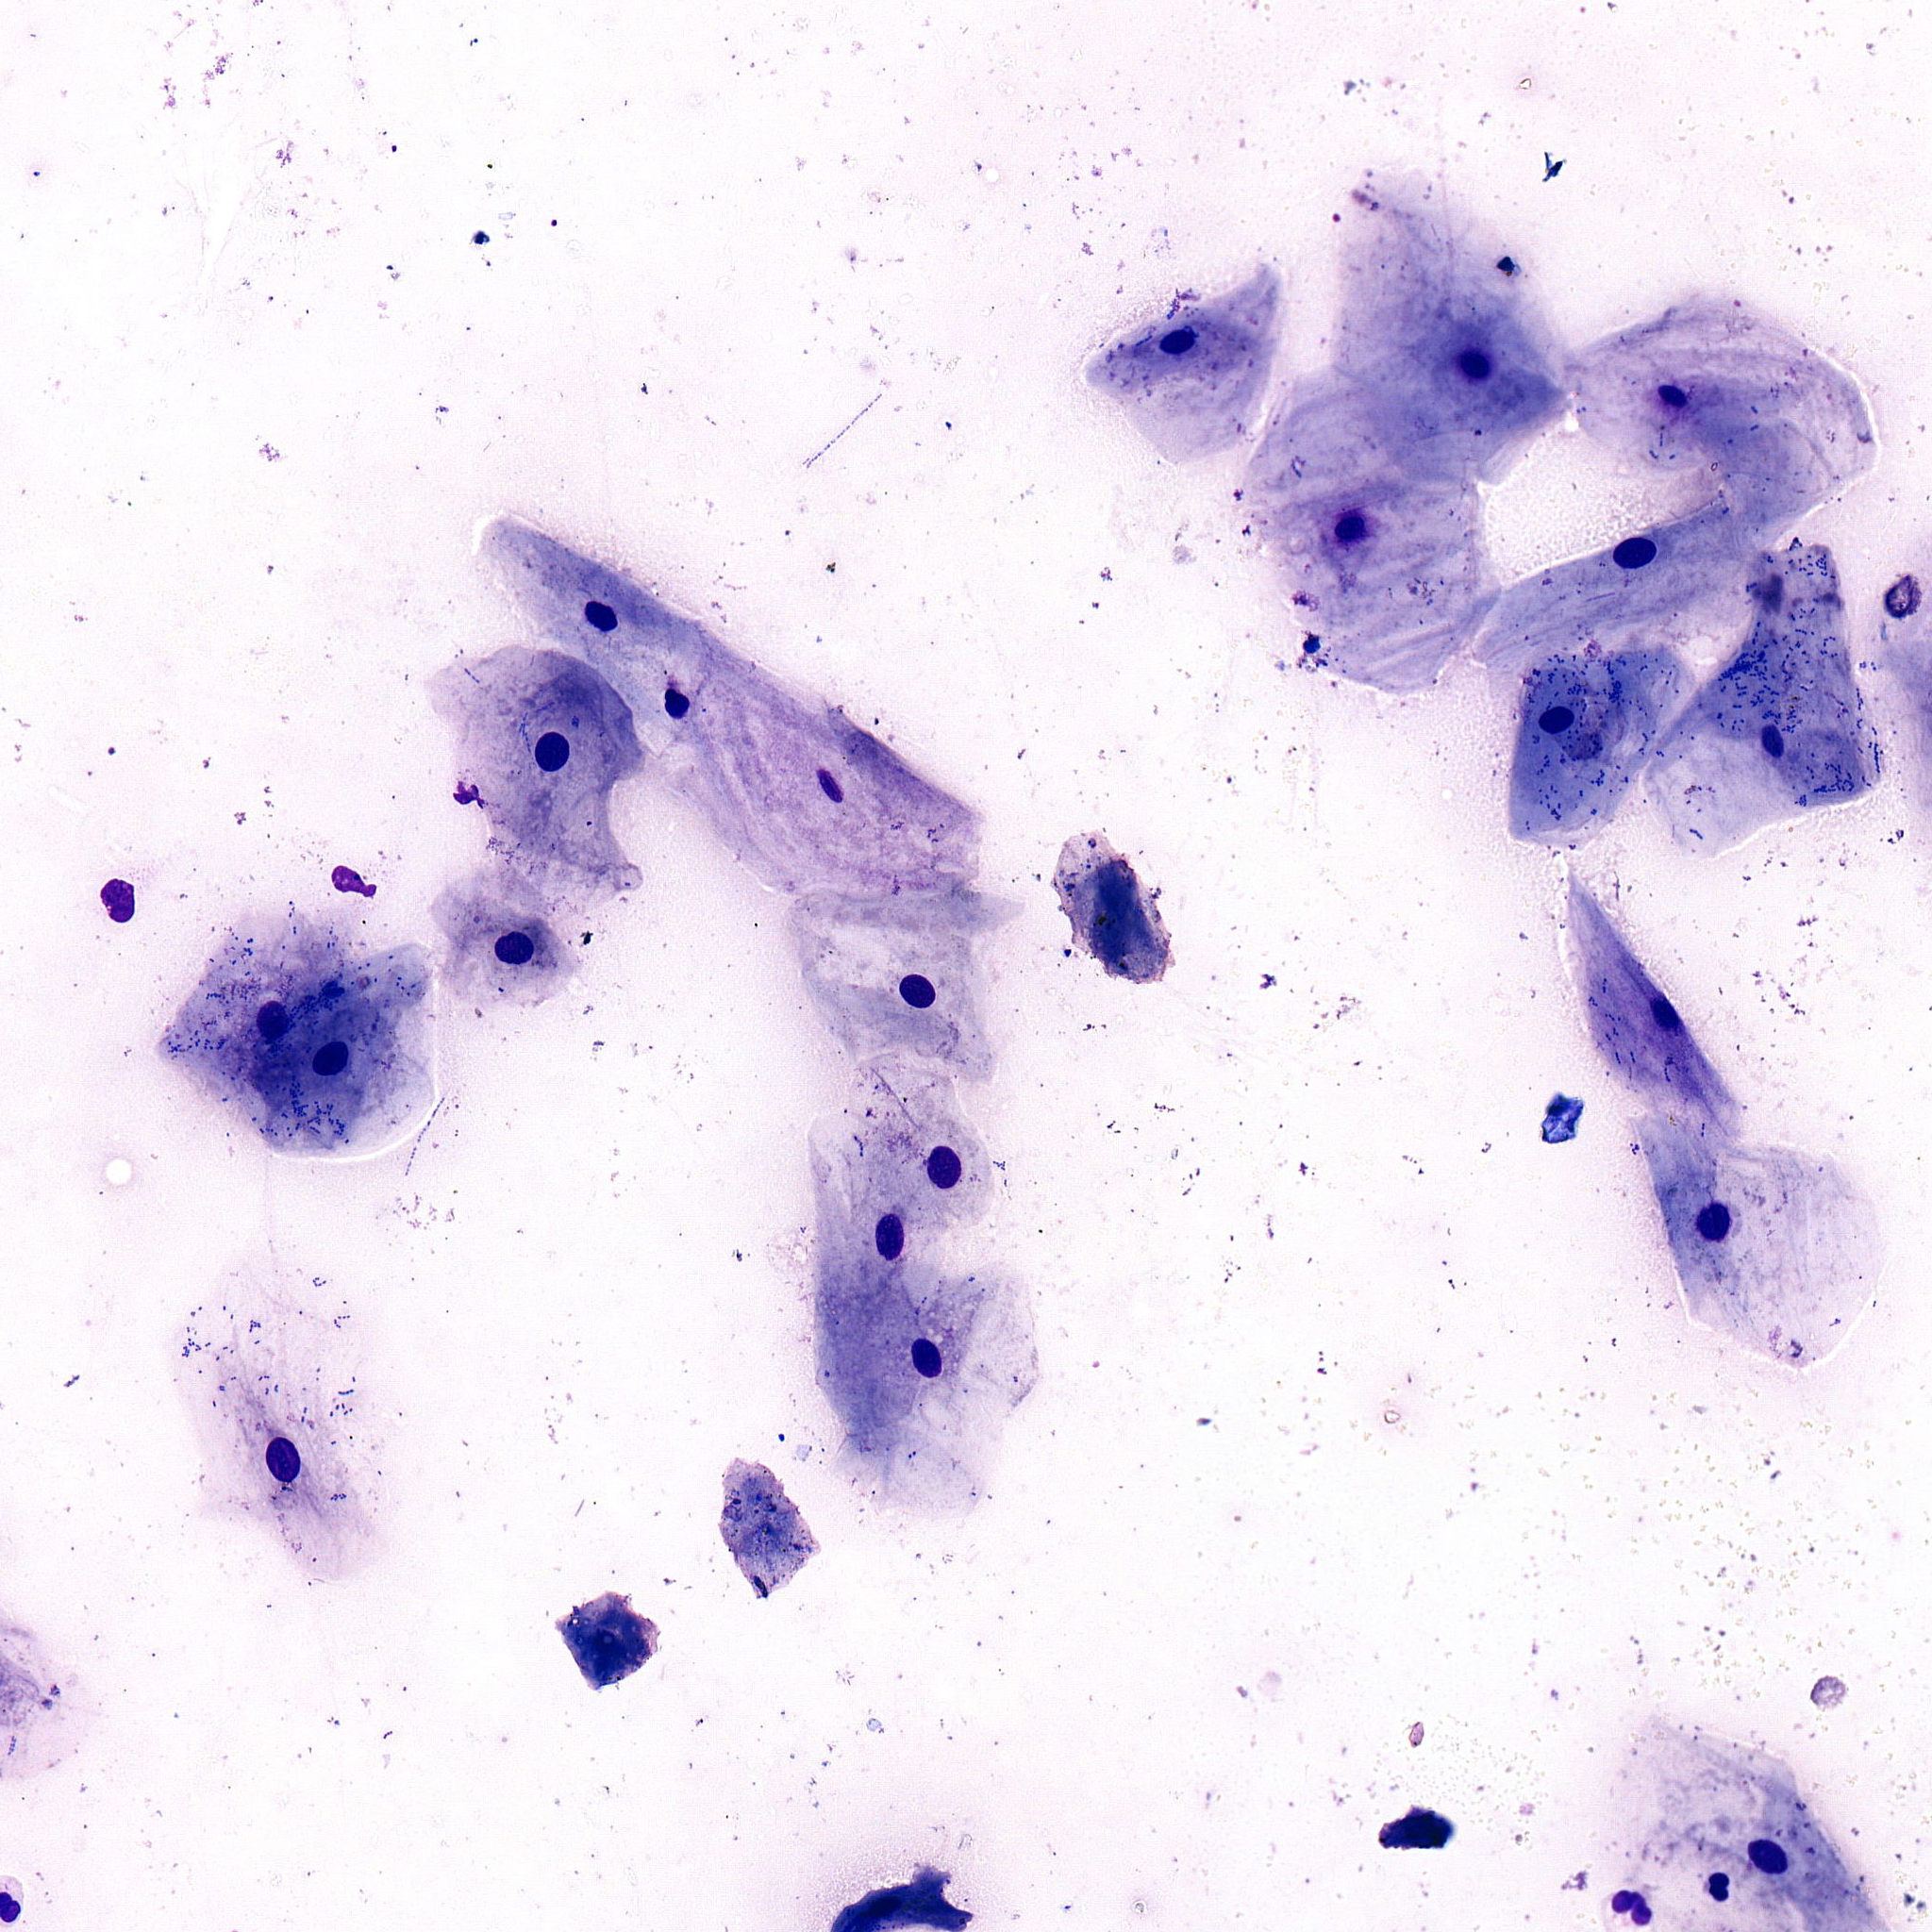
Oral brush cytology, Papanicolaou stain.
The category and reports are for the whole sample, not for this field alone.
The sample was graded category I on a scale from I to IV: normal or benign squamous epithelial cells, no cytological atypia.
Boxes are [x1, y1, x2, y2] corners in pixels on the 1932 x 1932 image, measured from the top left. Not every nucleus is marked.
Nuclei: [1158, 330, 1194, 354]; [1462, 350, 1490, 378]; [1658, 385, 1687, 407]; [1335, 509, 1366, 539]; [1613, 537, 1657, 569]; [585, 600, 617, 632]; [665, 690, 690, 718]; [1540, 707, 1574, 733]; [1761, 724, 1784, 758]; [534, 732, 570, 773]; [817, 770, 842, 802]; [495, 932, 533, 963]; [899, 974, 937, 1010]; [1649, 995, 1683, 1030]; [257, 1001, 289, 1040]; [313, 1041, 348, 1075]; [927, 1146, 962, 1188]; [1696, 1202, 1731, 1241]; [875, 1214, 904, 1260]; [912, 1339, 942, 1378]; [264, 1438, 301, 1482]; [1747, 1839, 1788, 1874]
First report, for the patient: Normal.
Second report, for this slide: NILM.